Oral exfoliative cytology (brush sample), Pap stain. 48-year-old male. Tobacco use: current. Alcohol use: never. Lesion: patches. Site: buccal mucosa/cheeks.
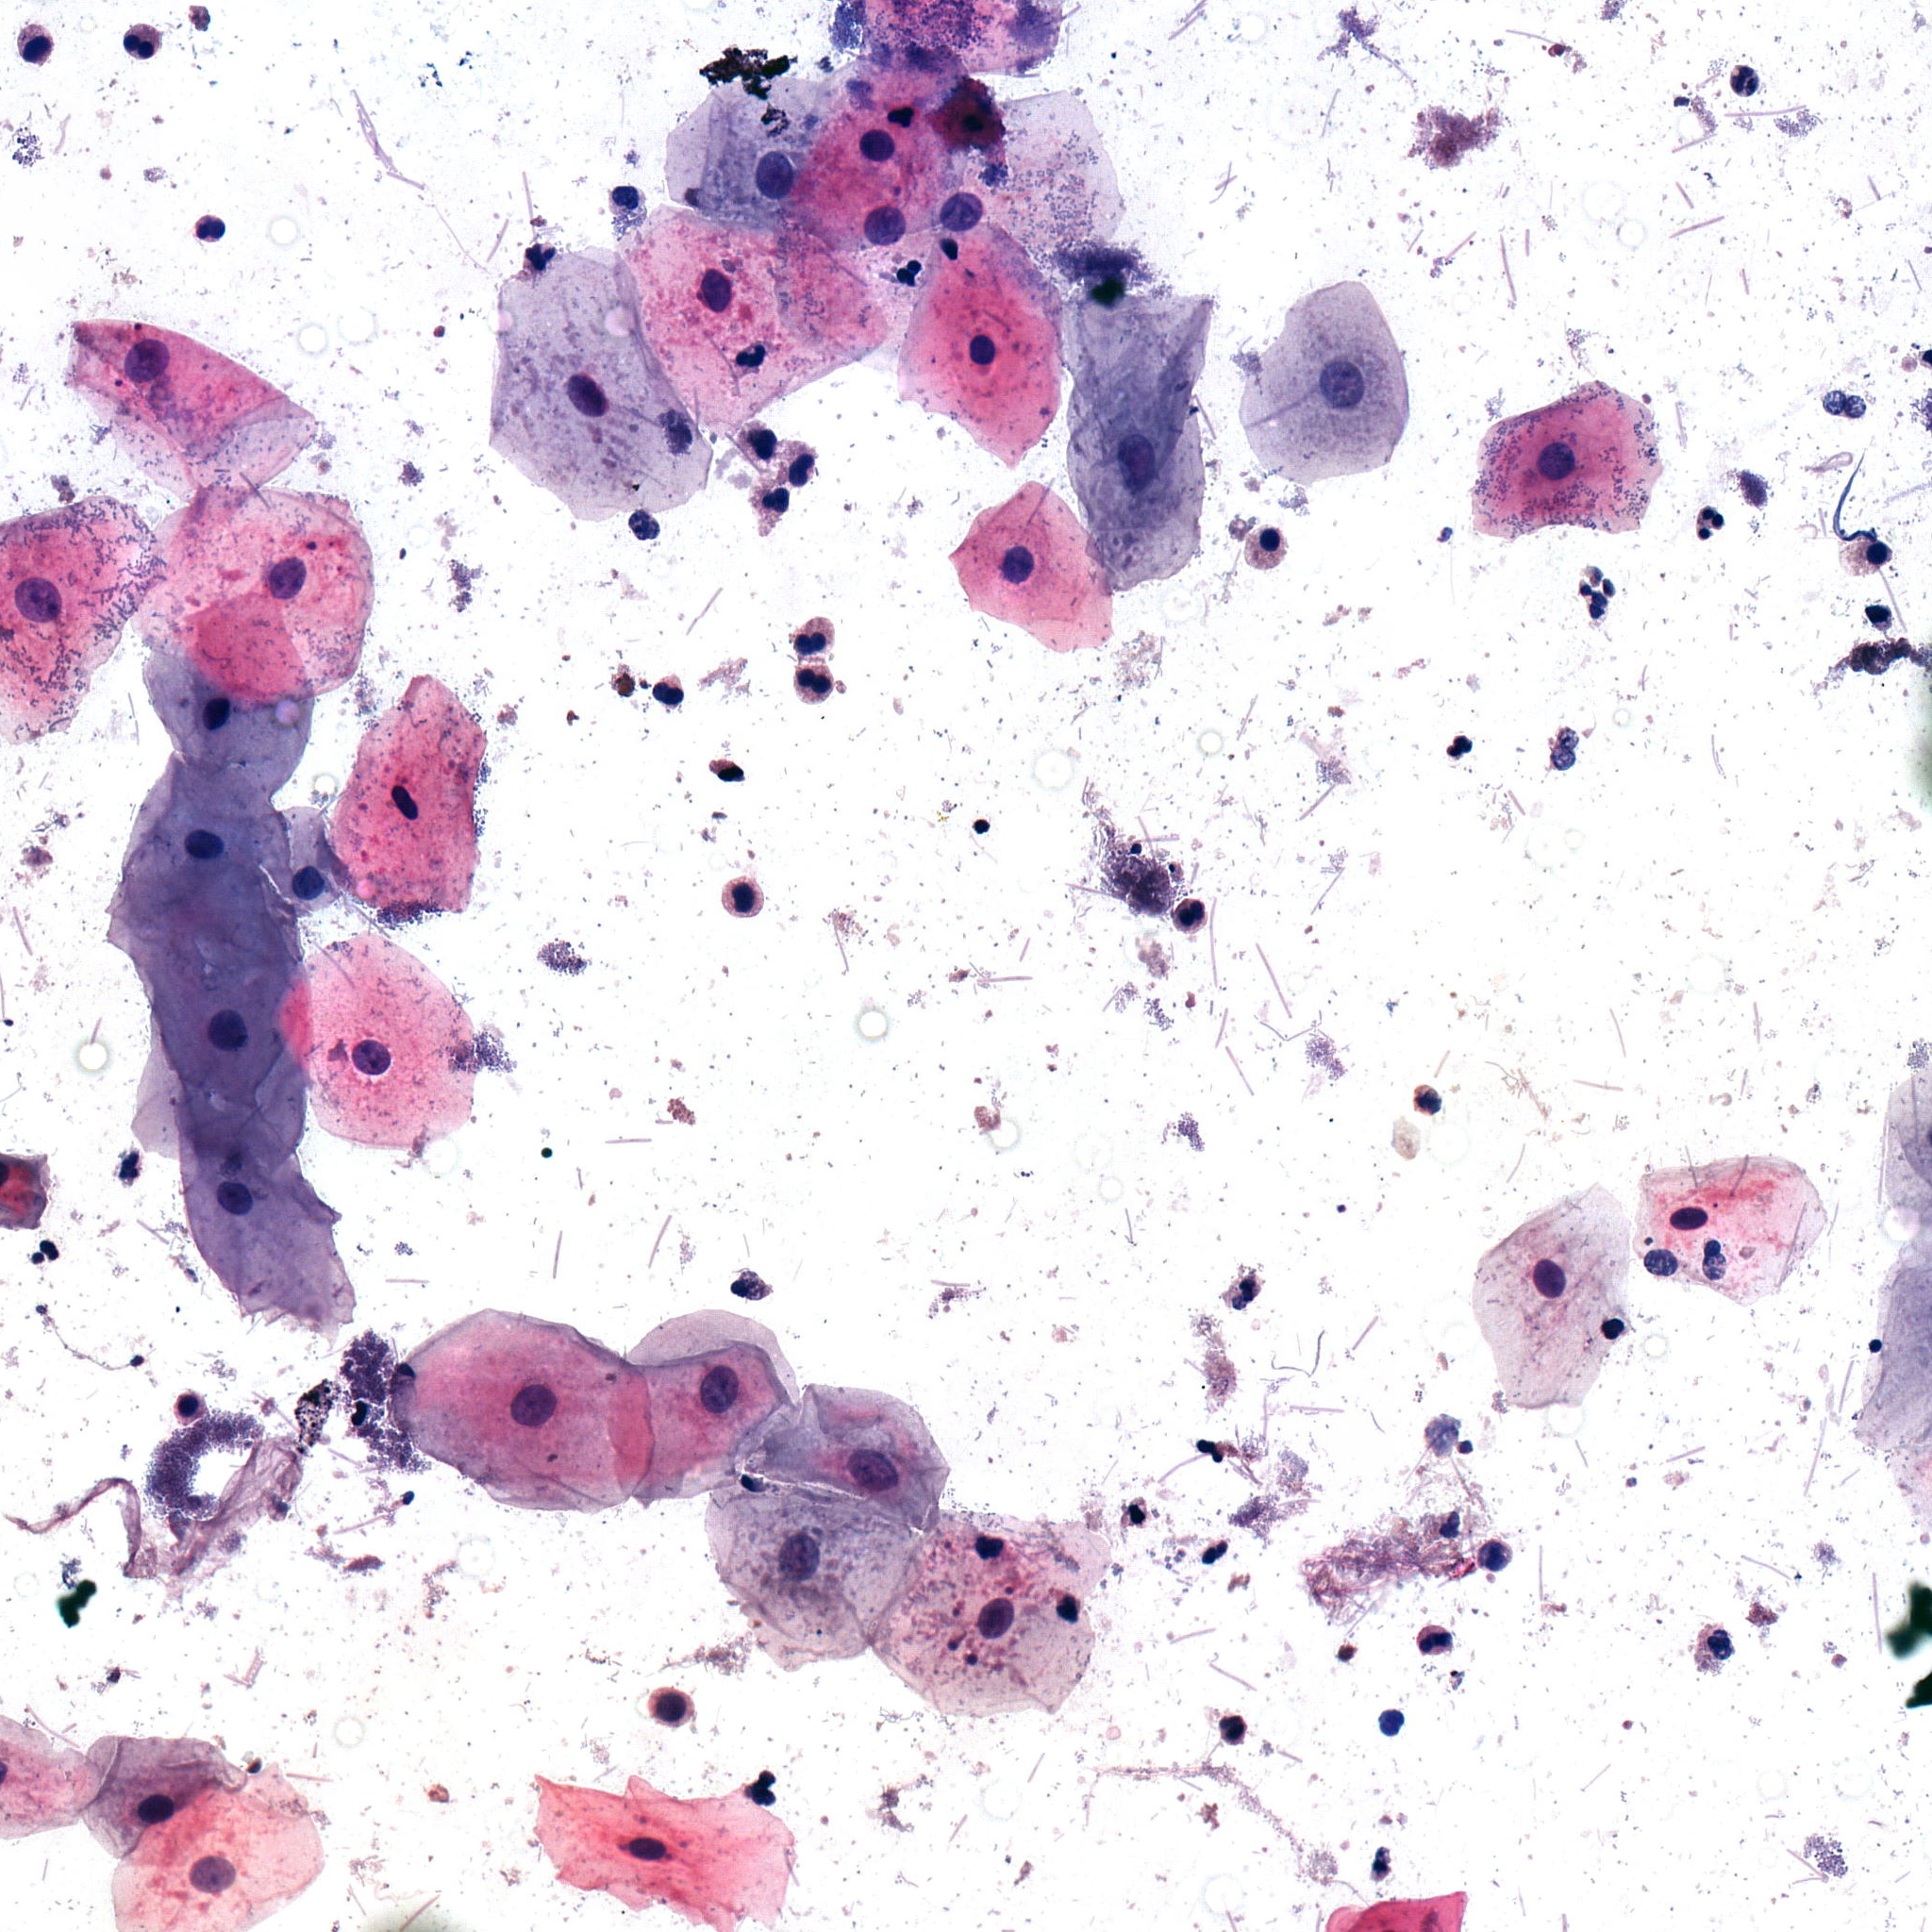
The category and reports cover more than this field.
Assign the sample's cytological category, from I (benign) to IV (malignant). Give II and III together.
Category I: benign squamous cells without atypia.
First report, for the patient: Normal.
Second report, for this slide: NILM.
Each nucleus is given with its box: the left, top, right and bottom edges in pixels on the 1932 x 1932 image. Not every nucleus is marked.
Nuclei: left=860, top=130, right=893, bottom=160; left=758, top=151, right=792, bottom=197; left=942, top=192, right=984, bottom=231; left=863, top=207, right=905, bottom=244; left=703, top=269, right=731, bottom=310; left=968, top=334, right=995, bottom=364; left=125, top=341, right=168, bottom=383; left=1321, top=362, right=1363, bottom=407; left=568, top=375, right=608, bottom=418; left=1538, top=442, right=1576, bottom=481; left=1120, top=435, right=1156, bottom=490; left=1002, top=544, right=1035, bottom=584; left=272, top=558, right=304, bottom=600; left=15, top=579, right=62, bottom=623; left=204, top=698, right=230, bottom=730; left=185, top=829, right=223, bottom=859; left=291, top=865, right=321, bottom=898; left=208, top=1010, right=246, bottom=1052; left=351, top=1040, right=391, bottom=1075; left=217, top=1181, right=254, bottom=1215; left=1669, top=1207, right=1707, bottom=1232; left=1535, top=1258, right=1565, bottom=1297; left=700, top=1366, right=738, bottom=1414; left=509, top=1386, right=556, bottom=1426; left=848, top=1451, right=899, bottom=1493; left=780, top=1534, right=818, bottom=1581; left=979, top=1600, right=1015, bottom=1639; left=138, top=1794, right=175, bottom=1824; left=628, top=1837, right=667, bottom=1861; left=191, top=1857, right=235, bottom=1892